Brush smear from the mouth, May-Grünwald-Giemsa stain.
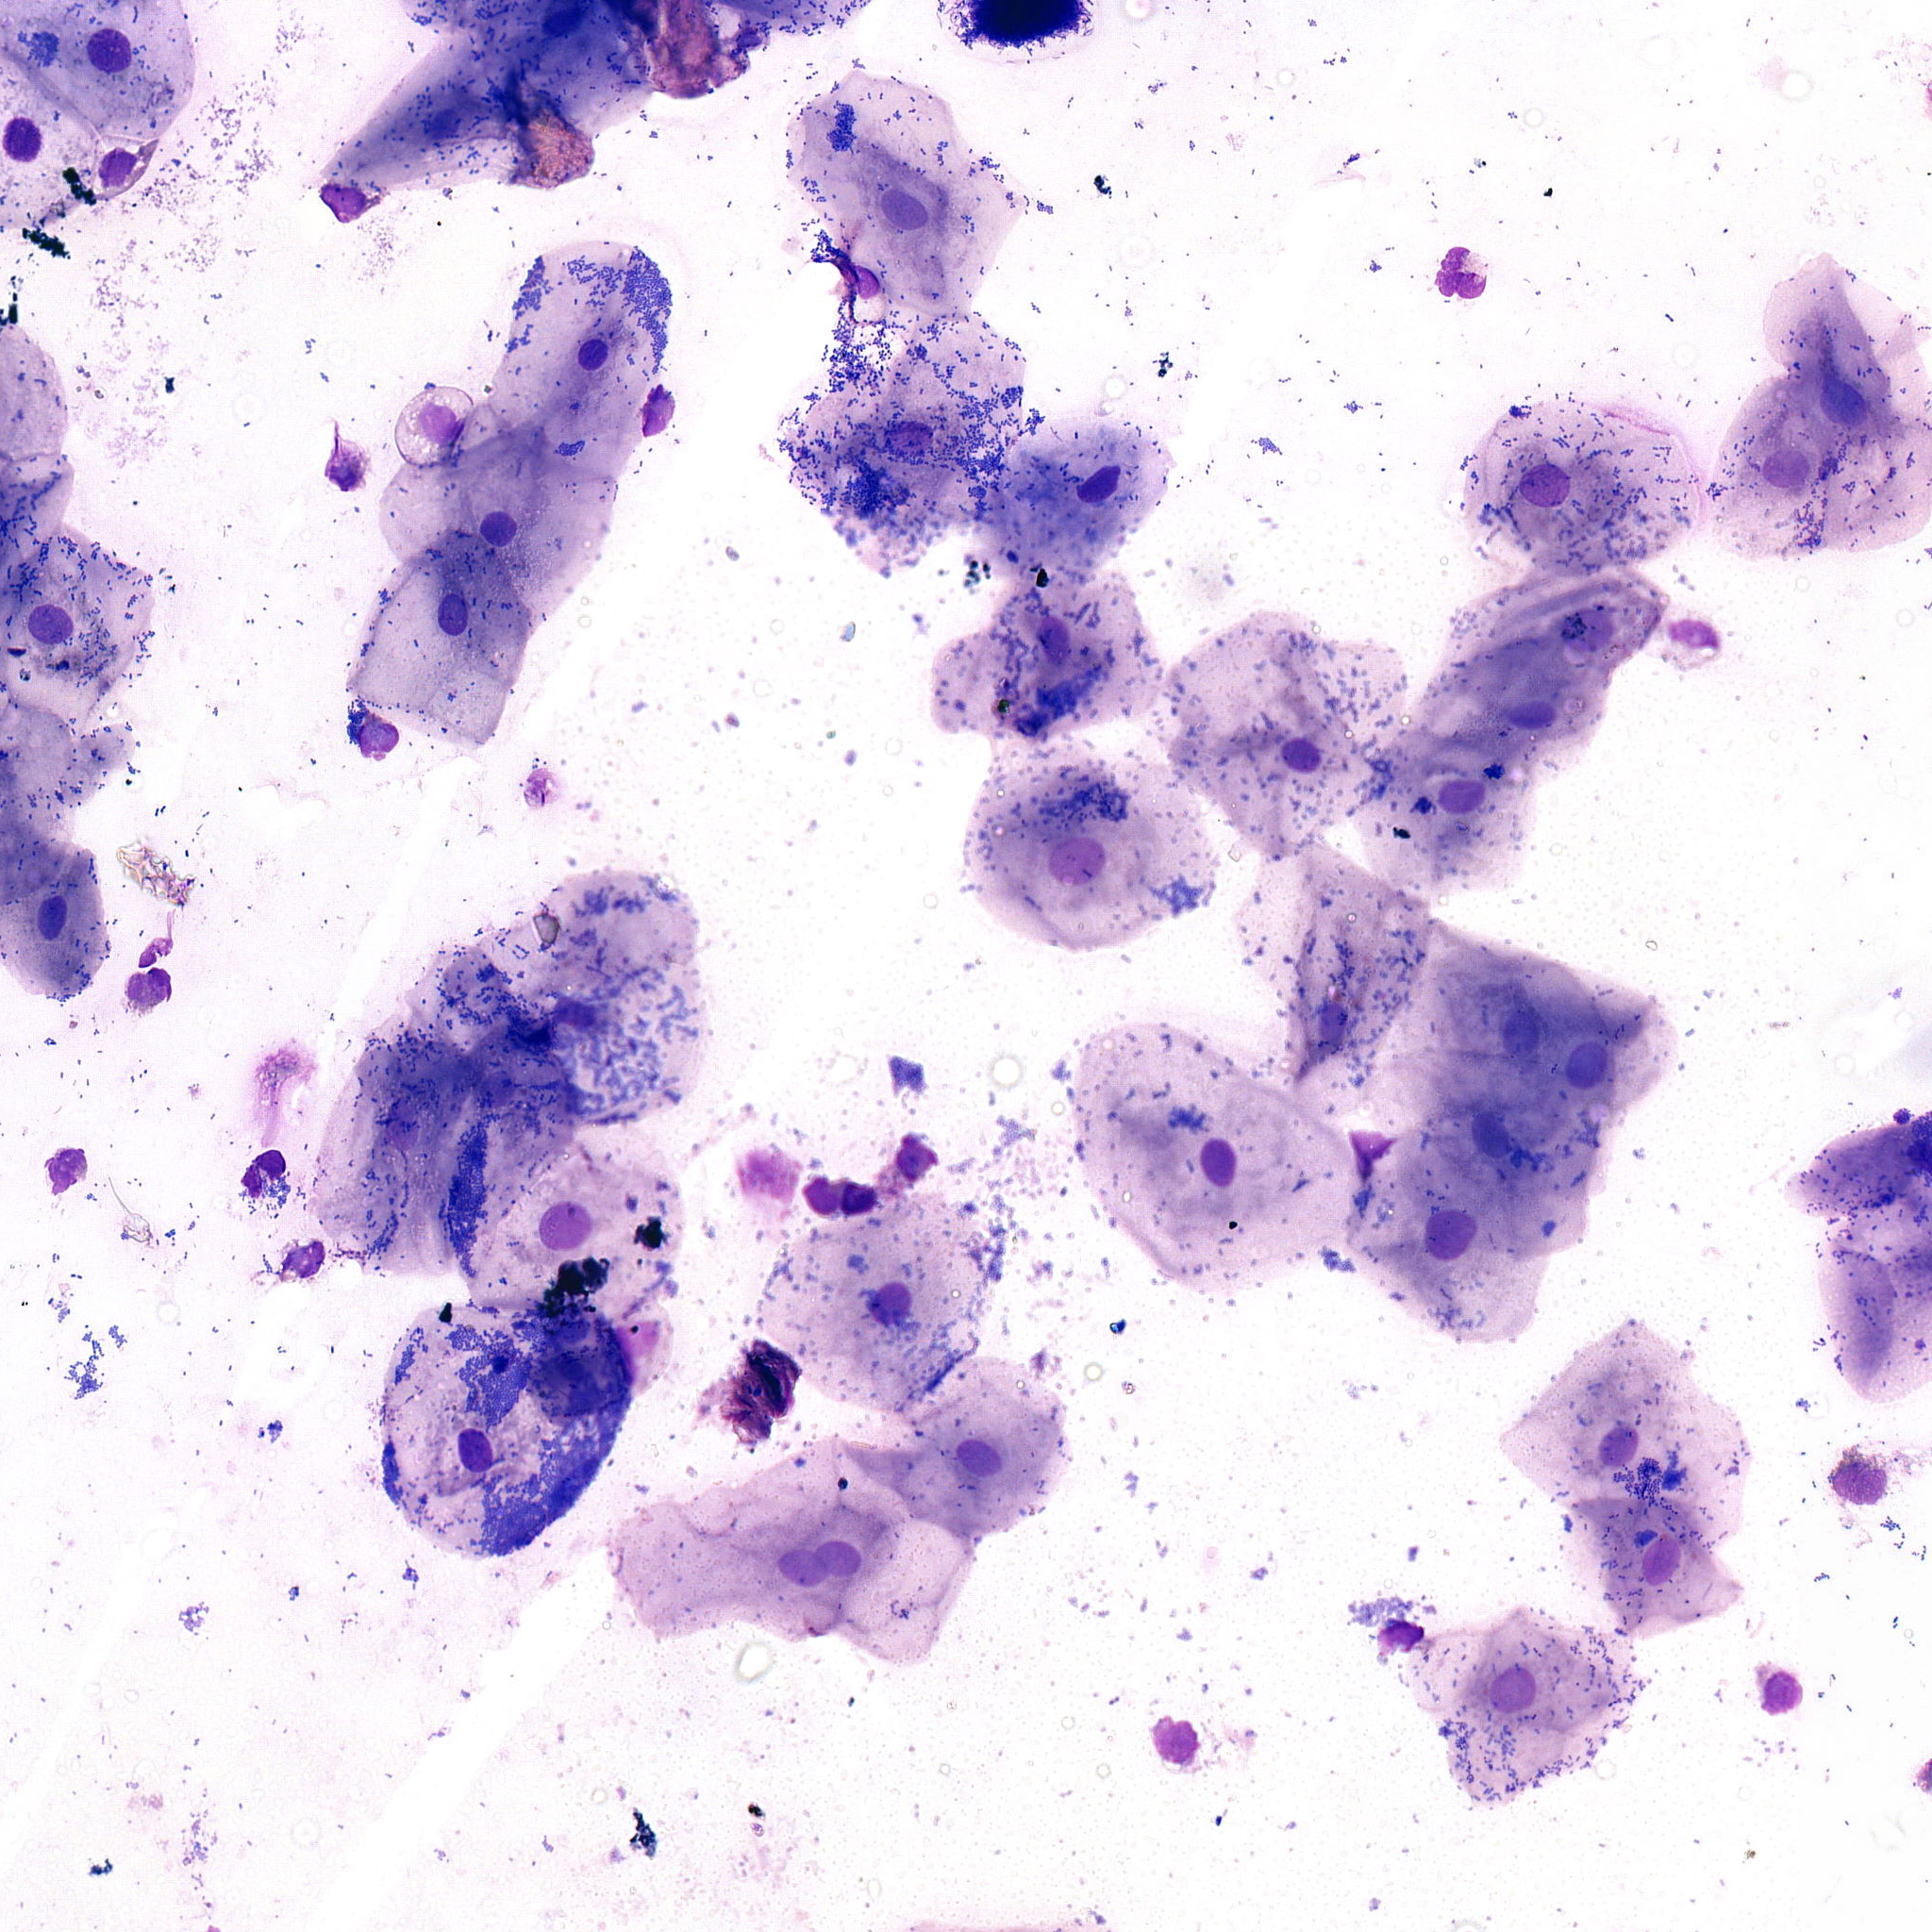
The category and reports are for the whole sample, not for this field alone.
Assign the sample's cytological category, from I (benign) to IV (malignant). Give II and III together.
Category I: benign squamous cells without atypia.
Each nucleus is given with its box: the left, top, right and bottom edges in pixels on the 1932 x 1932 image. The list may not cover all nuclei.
Nuclei: left=86, top=29, right=130, bottom=73; left=427, top=110, right=463, bottom=141; left=3, top=117, right=40, bottom=161; left=101, top=148, right=136, bottom=186; left=881, top=189, right=927, bottom=229; left=578, top=339, right=609, bottom=370; left=1820, top=376, right=1867, bottom=425; left=421, top=405, right=458, bottom=444; left=884, top=421, right=936, bottom=459; left=1760, top=447, right=1808, bottom=487; left=1518, top=460, right=1570, bottom=507; left=479, top=511, right=516, bottom=546; left=438, top=593, right=467, bottom=635; left=27, top=604, right=72, bottom=644; left=1560, top=608, right=1613, bottom=650; left=1037, top=616, right=1071, bottom=660; left=1506, top=702, right=1555, bottom=728; left=1280, top=737, right=1322, bottom=773; left=1437, top=778, right=1483, bottom=814; left=1046, top=838, right=1106, bottom=884; left=38, top=896, right=66, bottom=939; left=1499, top=1009, right=1539, bottom=1057; left=1565, top=1042, right=1607, bottom=1087; left=1471, top=1110, right=1511, bottom=1158; left=1200, top=1139, right=1235, bottom=1186; left=539, top=1201, right=593, bottom=1249; left=1424, top=1210, right=1475, bottom=1259; left=866, top=1281, right=912, bottom=1326; left=1598, top=1424, right=1638, bottom=1466; left=458, top=1428, right=493, bottom=1471; left=953, top=1439, right=1001, bottom=1476; left=817, top=1541, right=860, bottom=1574; left=1641, top=1534, right=1680, bottom=1585; left=778, top=1549, right=824, bottom=1586; left=1488, top=1668, right=1536, bottom=1713
Patient's initial cytology report: Normal.
Review of this slide: Inflammation.